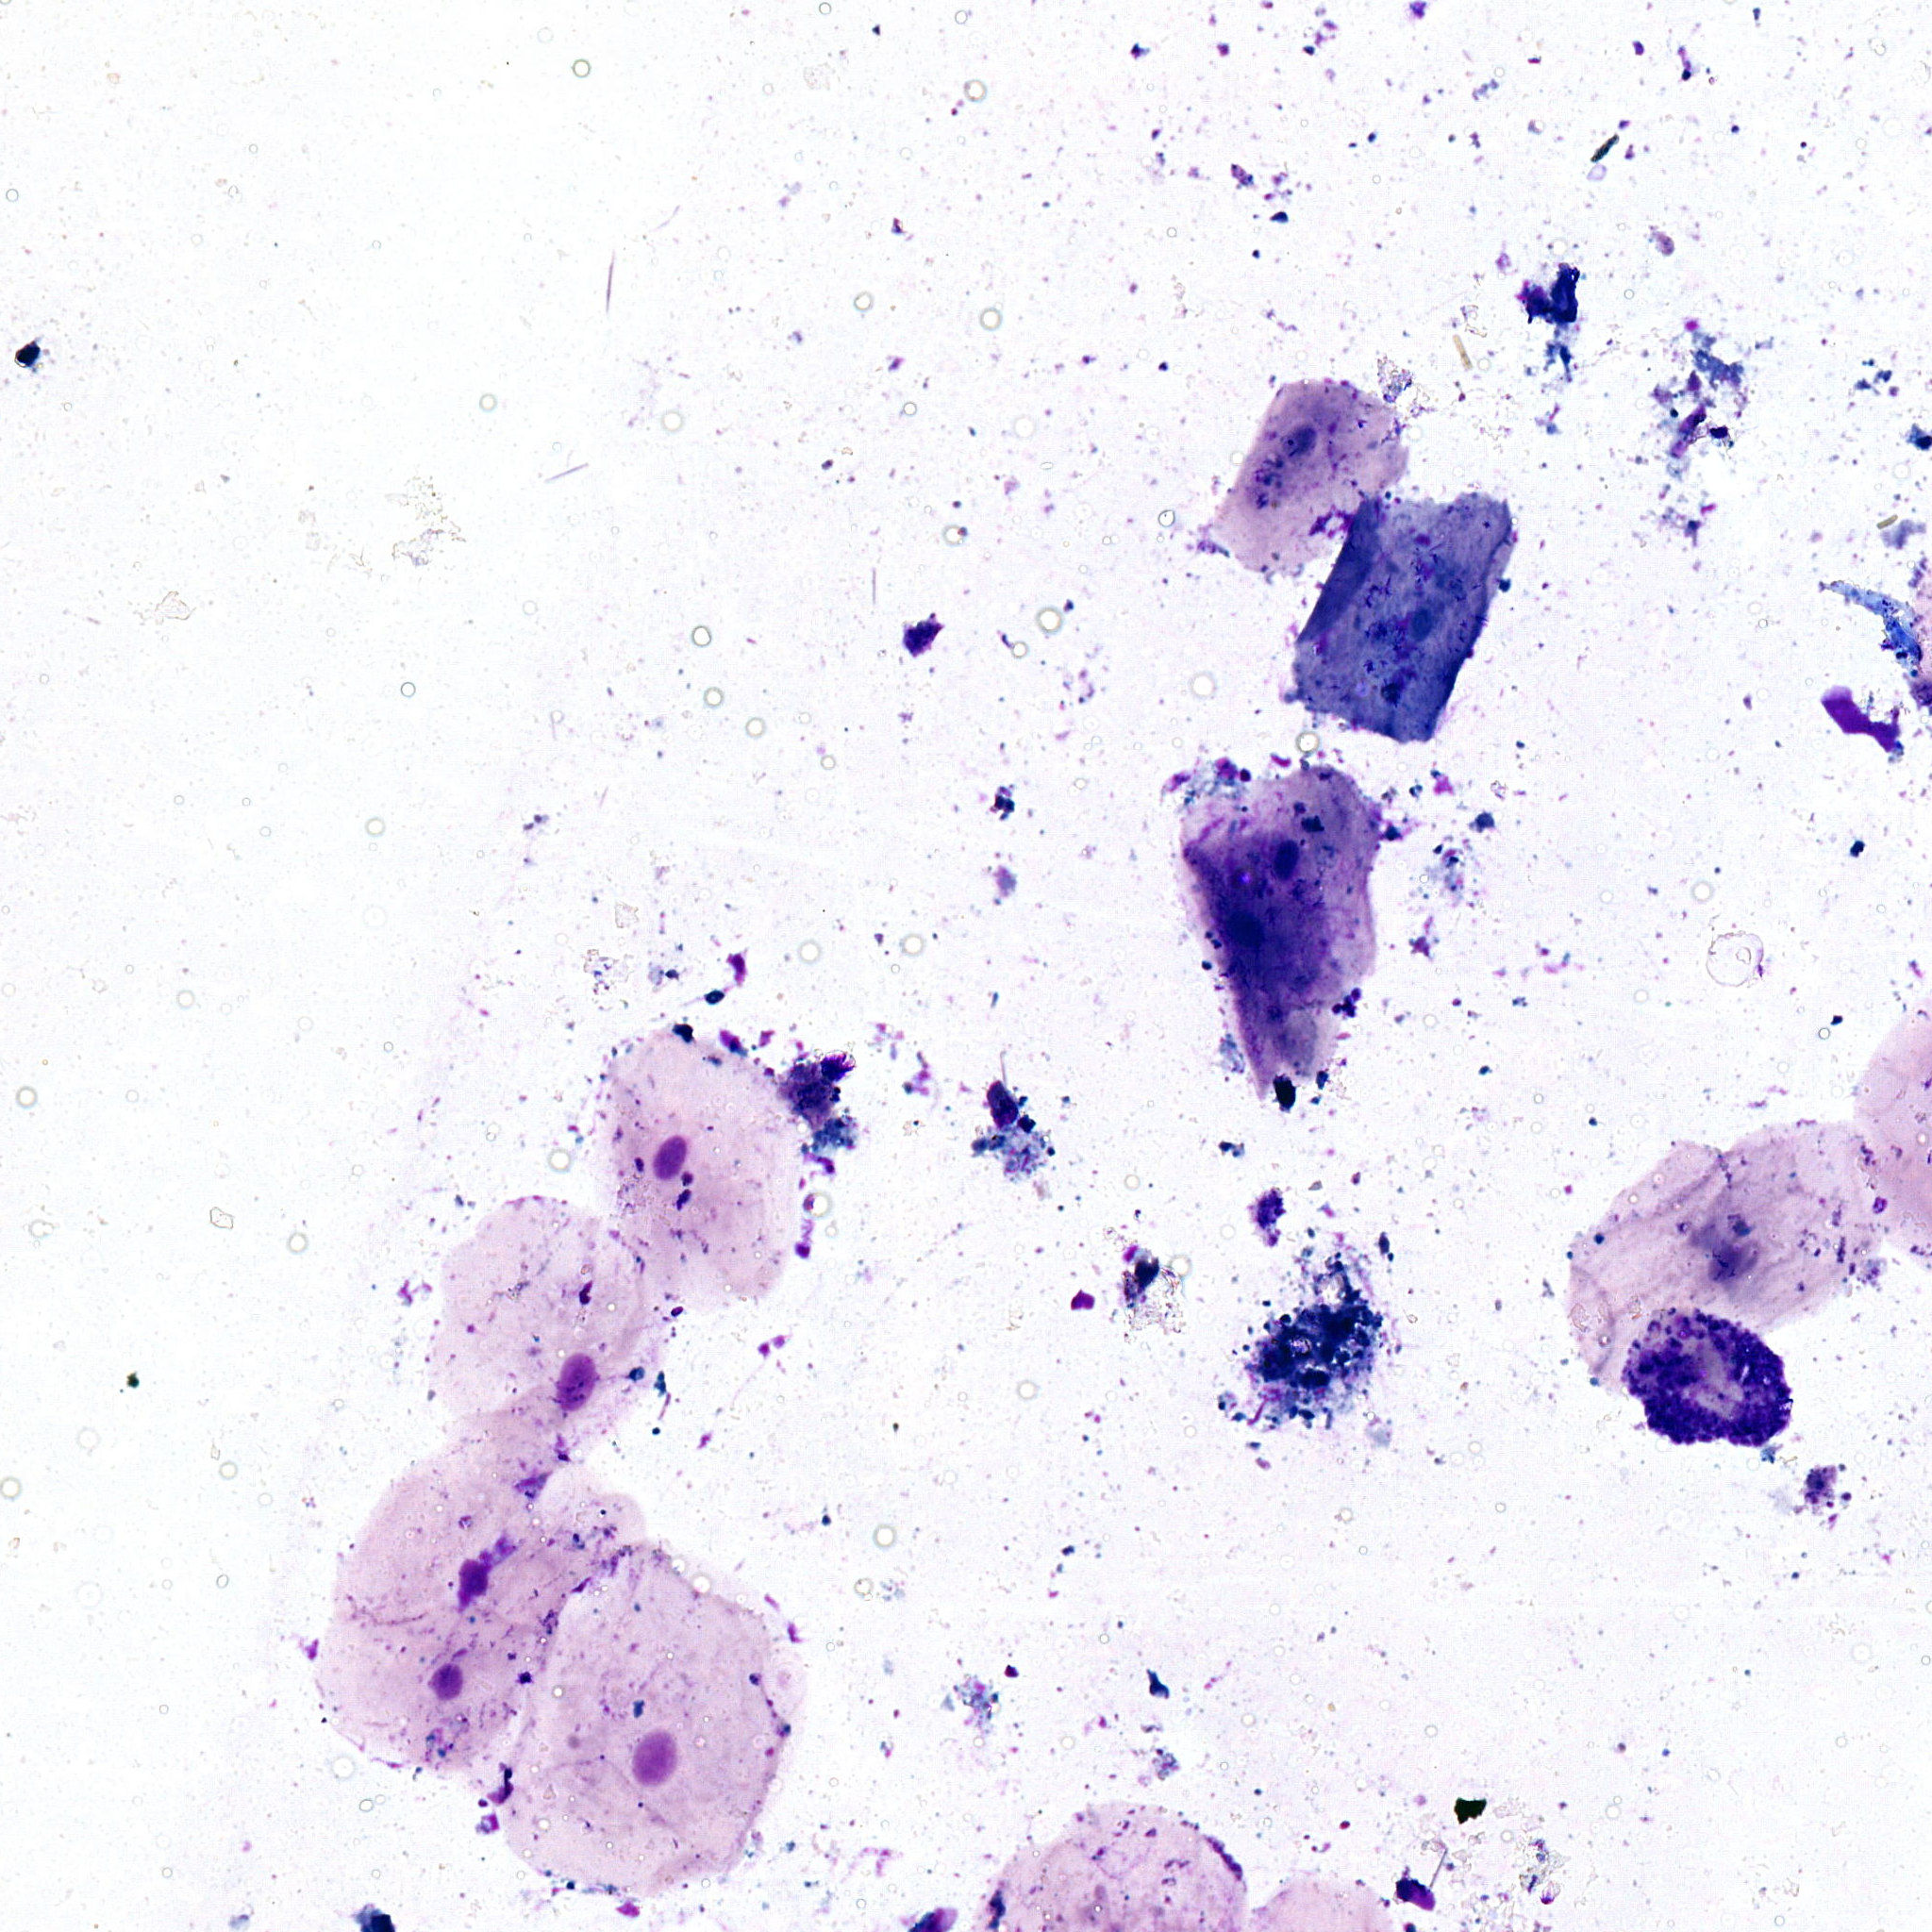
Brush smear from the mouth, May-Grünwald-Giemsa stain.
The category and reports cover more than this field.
Sample category I (scale I to IV): benign squamous cells without atypia.
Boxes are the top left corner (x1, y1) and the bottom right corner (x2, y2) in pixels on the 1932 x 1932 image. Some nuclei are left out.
Nuclei: x1=1282, y1=426, x2=1317, y2=460; x1=1407, y1=606, x2=1431, y2=643; x1=1274, y1=841, x2=1298, y2=880; x1=1227, y1=915, x2=1263, y2=942; x1=652, y1=1135, x2=688, y2=1180; x1=1709, y1=1245, x2=1740, y2=1282; x1=555, y1=1355, x2=597, y2=1411; x1=457, y1=1561, x2=489, y2=1606; x1=428, y1=1664, x2=463, y2=1702; x1=632, y1=1733, x2=678, y2=1786
Original report on the patient: Normal.
Later read of this slide: NILM.